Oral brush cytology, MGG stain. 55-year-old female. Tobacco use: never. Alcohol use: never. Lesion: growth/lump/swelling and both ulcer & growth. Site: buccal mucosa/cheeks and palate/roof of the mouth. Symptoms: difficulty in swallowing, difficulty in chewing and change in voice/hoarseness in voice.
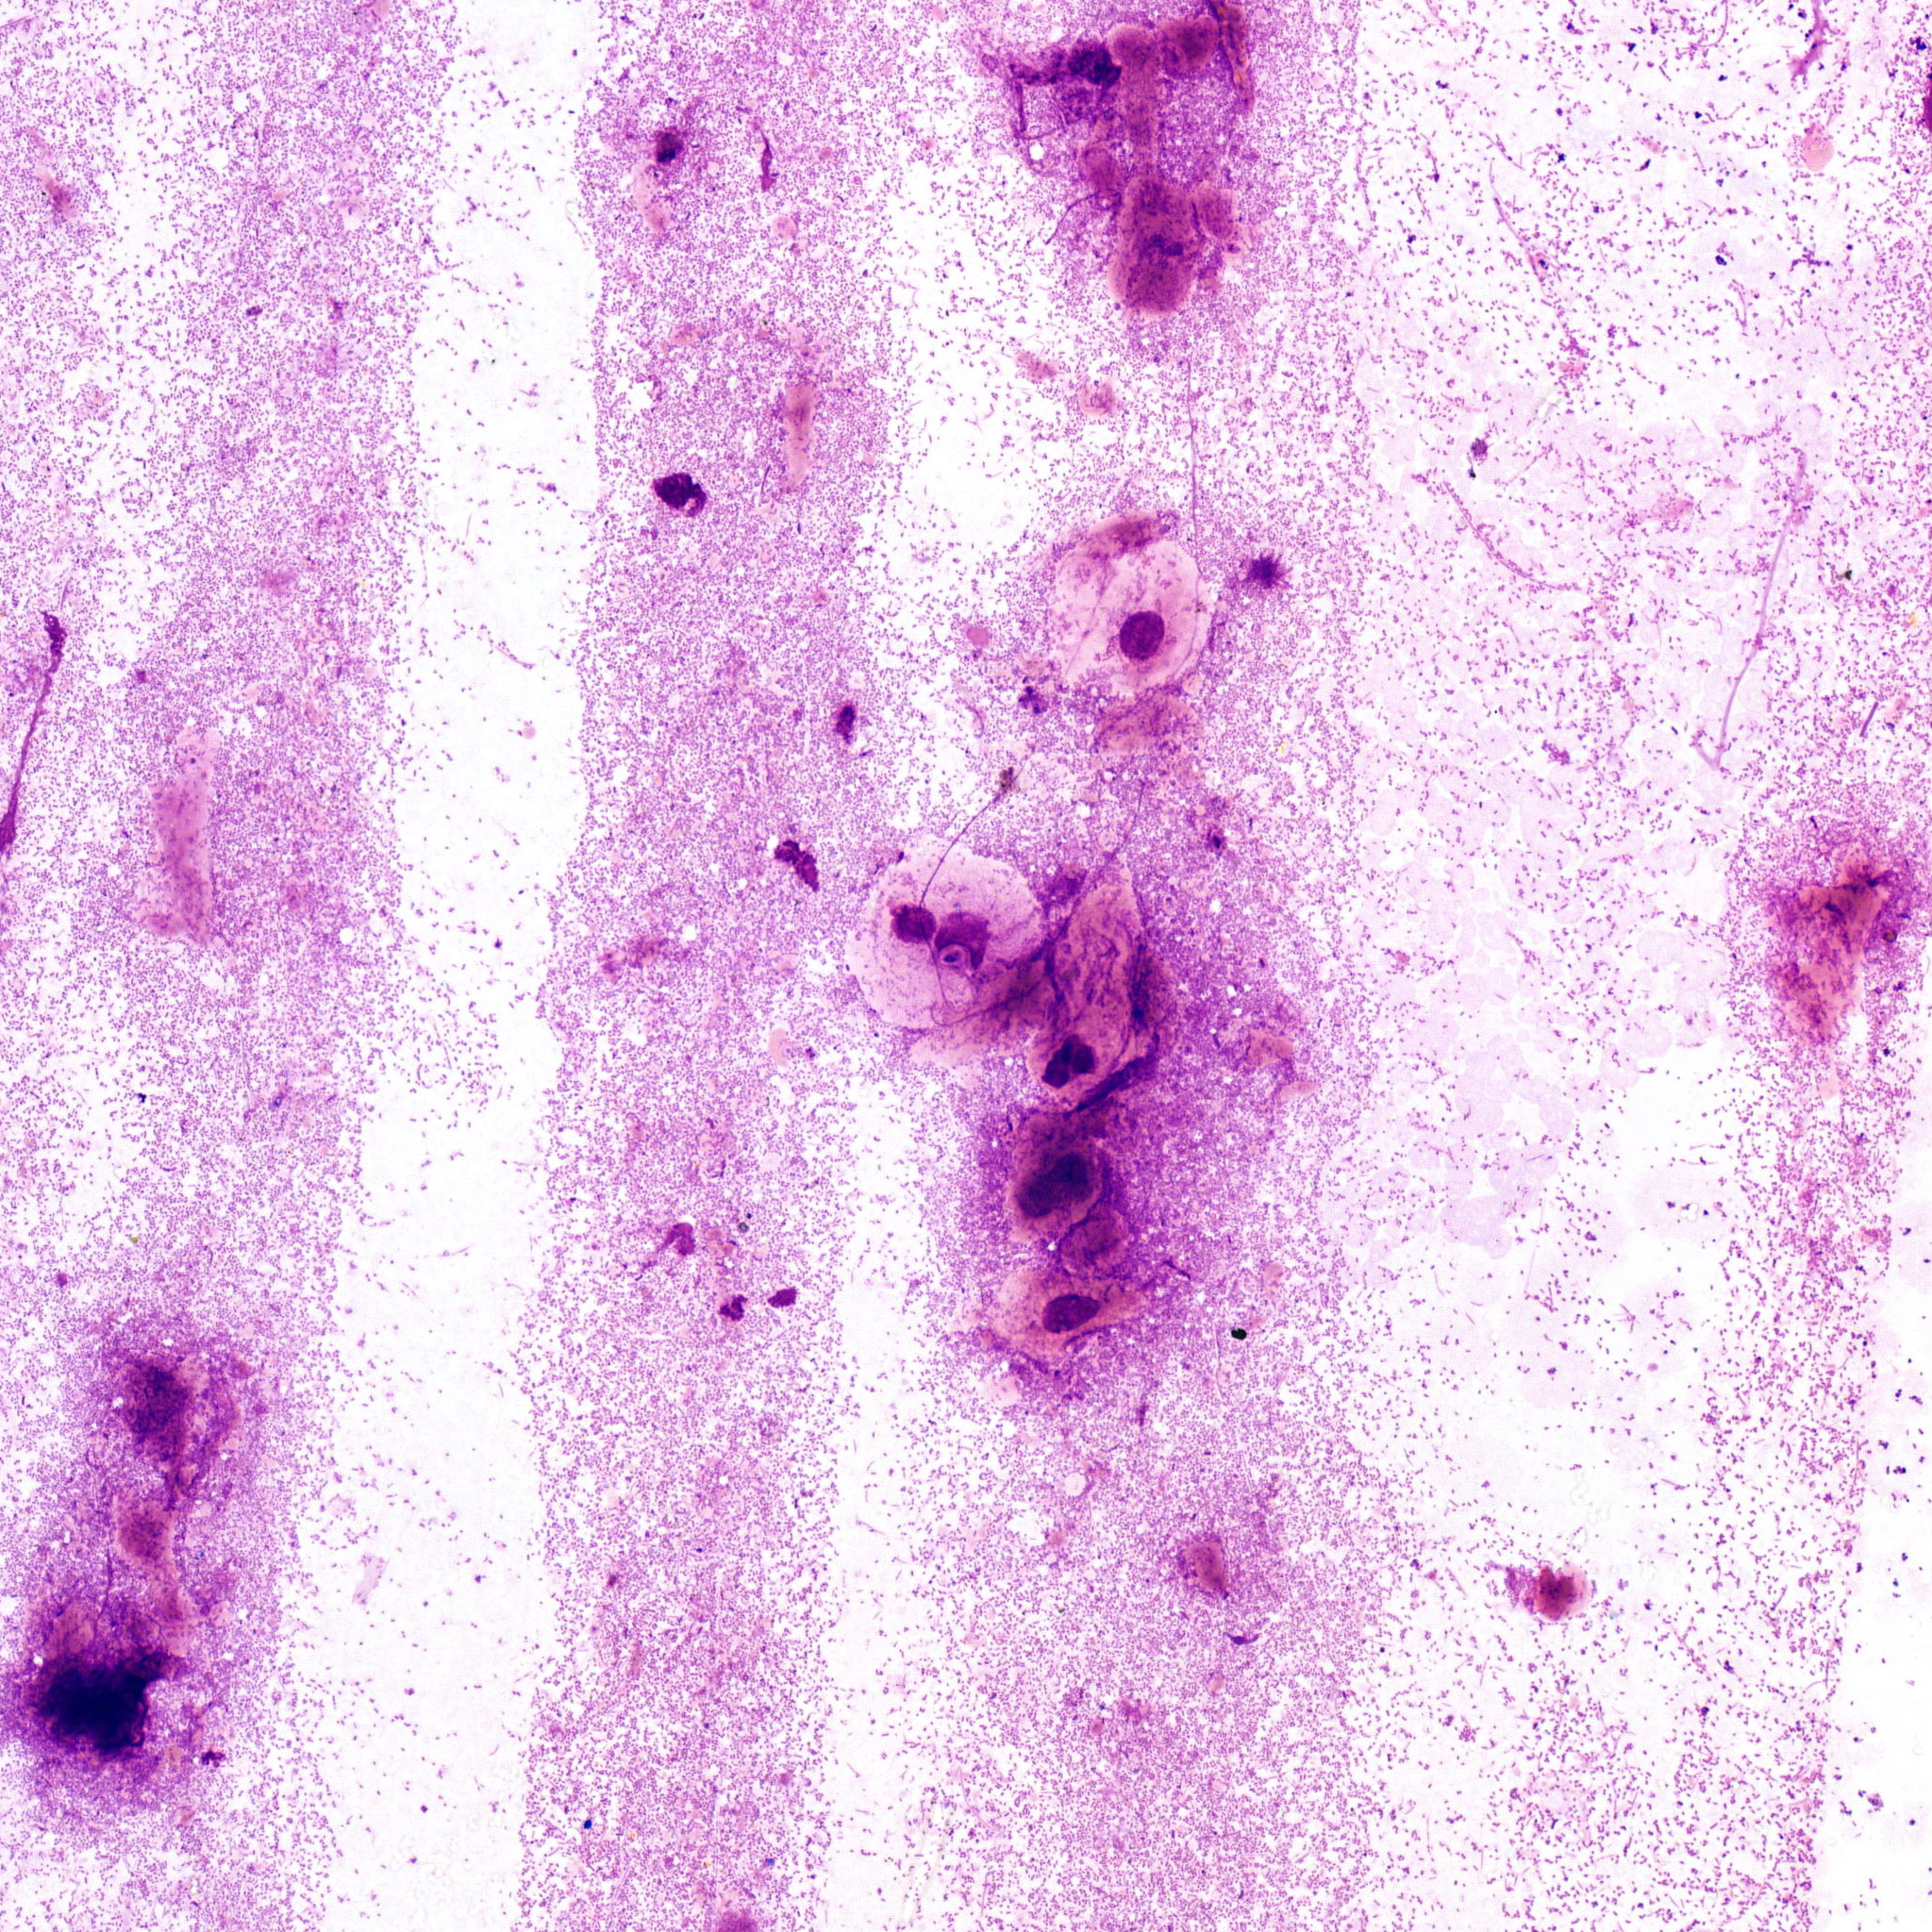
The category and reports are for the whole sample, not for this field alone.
Cytological category of the sample: I of IV, normal or benign squamous epithelial cells, no cytological atypia.
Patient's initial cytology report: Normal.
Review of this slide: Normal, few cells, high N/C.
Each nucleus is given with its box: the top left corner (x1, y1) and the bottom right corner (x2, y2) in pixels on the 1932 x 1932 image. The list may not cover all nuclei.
Nuclei: x1=1118, y1=610, x2=1164, y2=659; x1=891, y1=904, x2=936, y2=942; x1=1043, y1=1297, x2=1097, y2=1334